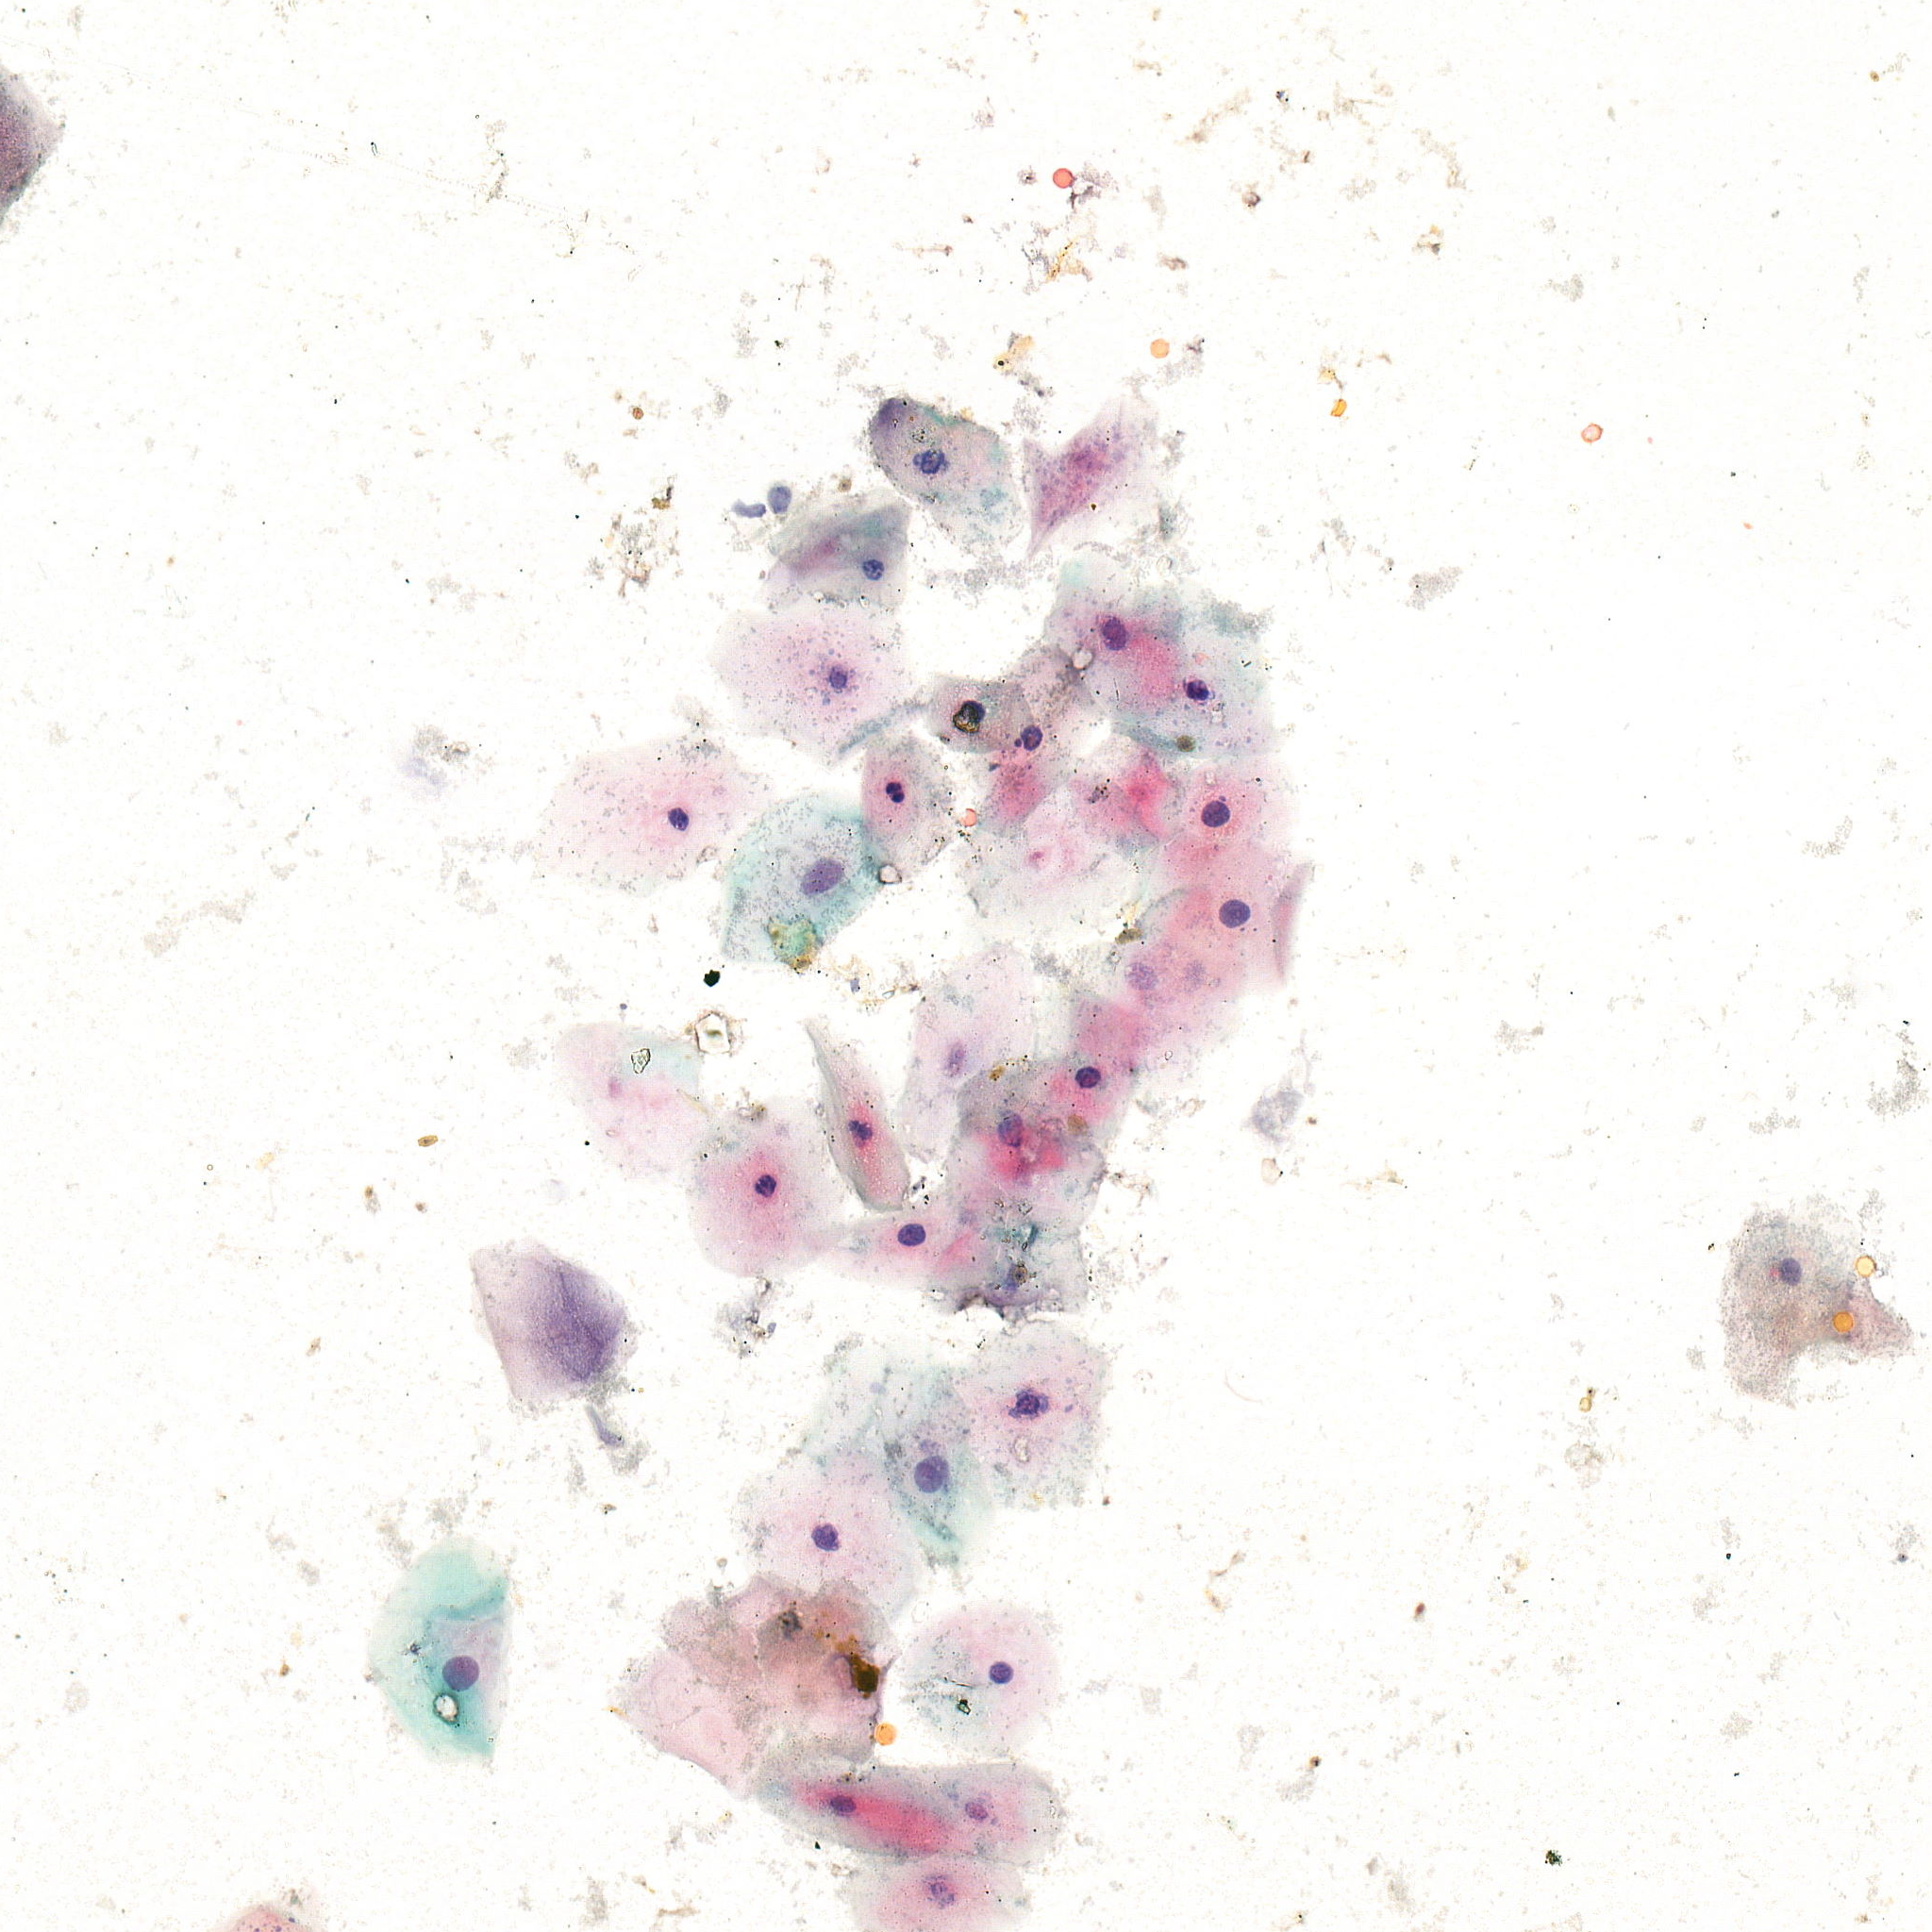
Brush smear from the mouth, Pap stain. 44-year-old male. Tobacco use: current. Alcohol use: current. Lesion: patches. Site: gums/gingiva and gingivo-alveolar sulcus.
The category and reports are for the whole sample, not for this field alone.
The sample was graded category I on a scale from I to IV: normal or benign squamous epithelial cells, no cytological atypia.
Original report on the patient: Absence of atypical or abnormal cells.
Later read of this slide: Normal.
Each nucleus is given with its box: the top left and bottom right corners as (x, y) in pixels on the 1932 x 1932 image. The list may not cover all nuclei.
Nuclei: (910, 448), (951, 474); (862, 559), (885, 581); (1103, 617), (1128, 651); (826, 664), (850, 690); (1183, 677), (1209, 703); (1021, 725), (1041, 752); (886, 781), (905, 804); (1201, 801), (1230, 827); (667, 807), (689, 831); (802, 858), (842, 896); (1218, 898), (1252, 929); (1074, 1067), (1101, 1089); (997, 1114), (1024, 1150); (849, 1120), (873, 1145); (755, 1174), (777, 1198); (897, 1223), (926, 1248); (1780, 1258), (1801, 1285); (1008, 1387), (1049, 1421); (916, 1454), (952, 1494); (811, 1524), (840, 1552); (989, 1659), (1014, 1685); (443, 1656), (479, 1690); (831, 1794), (858, 1812); (964, 1802), (989, 1822)